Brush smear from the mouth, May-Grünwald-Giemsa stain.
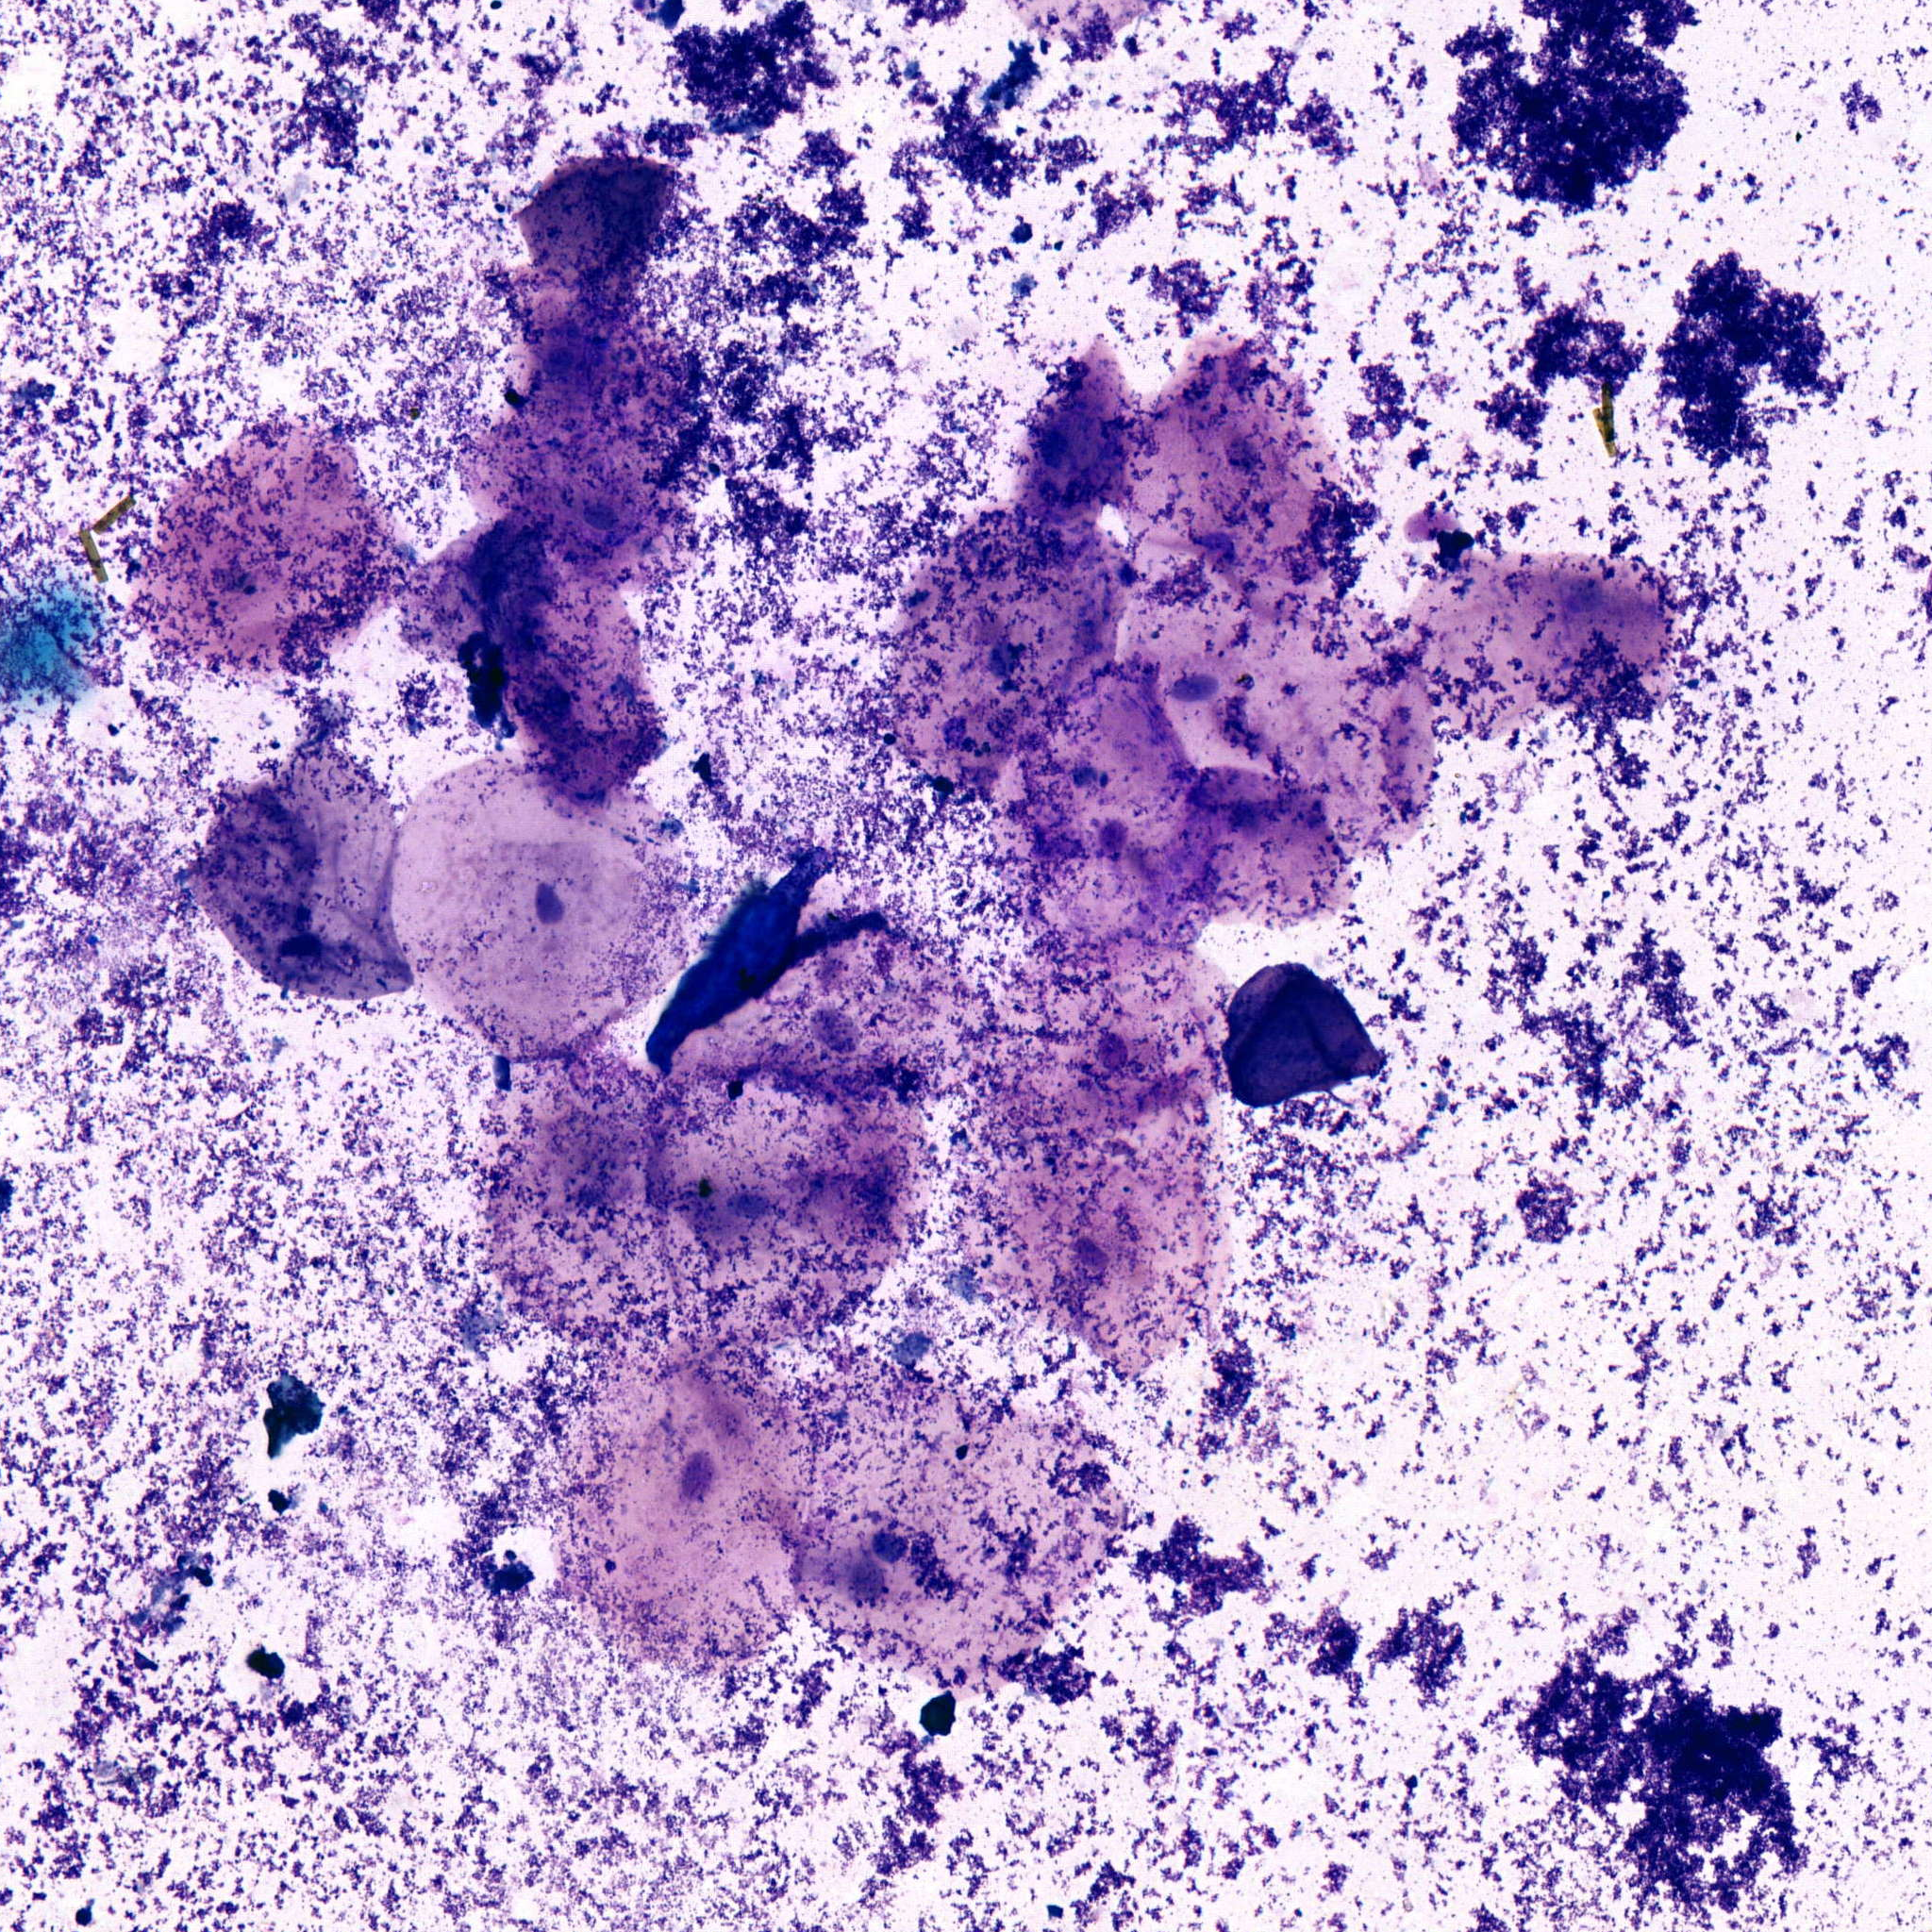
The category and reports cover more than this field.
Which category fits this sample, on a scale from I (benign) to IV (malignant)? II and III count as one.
Category I: normal or benign squamous epithelial cells, no cytological atypia.
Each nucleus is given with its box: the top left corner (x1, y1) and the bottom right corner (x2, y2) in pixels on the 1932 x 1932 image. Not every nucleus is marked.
Nuclei: x1=1225, y1=438, x2=1257, y2=471; x1=582, y1=503, x2=619, y2=530; x1=991, y1=644, x2=1024, y2=677; x1=1172, y1=674, x2=1218, y2=702; x1=1100, y1=820, x2=1128, y2=853; x1=535, y1=882, x2=563, y2=924; x1=812, y1=1009, x2=861, y2=1052; x1=1097, y1=1032, x2=1126, y2=1071; x1=731, y1=1192, x2=768, y2=1218; x1=1075, y1=1237, x2=1108, y2=1269; x1=681, y1=1450, x2=713, y2=1502; x1=872, y1=1531, x2=906, y2=1564; x1=851, y1=1561, x2=883, y2=1600
Patient's initial cytology report: Normal.
Review of this slide: NILM.